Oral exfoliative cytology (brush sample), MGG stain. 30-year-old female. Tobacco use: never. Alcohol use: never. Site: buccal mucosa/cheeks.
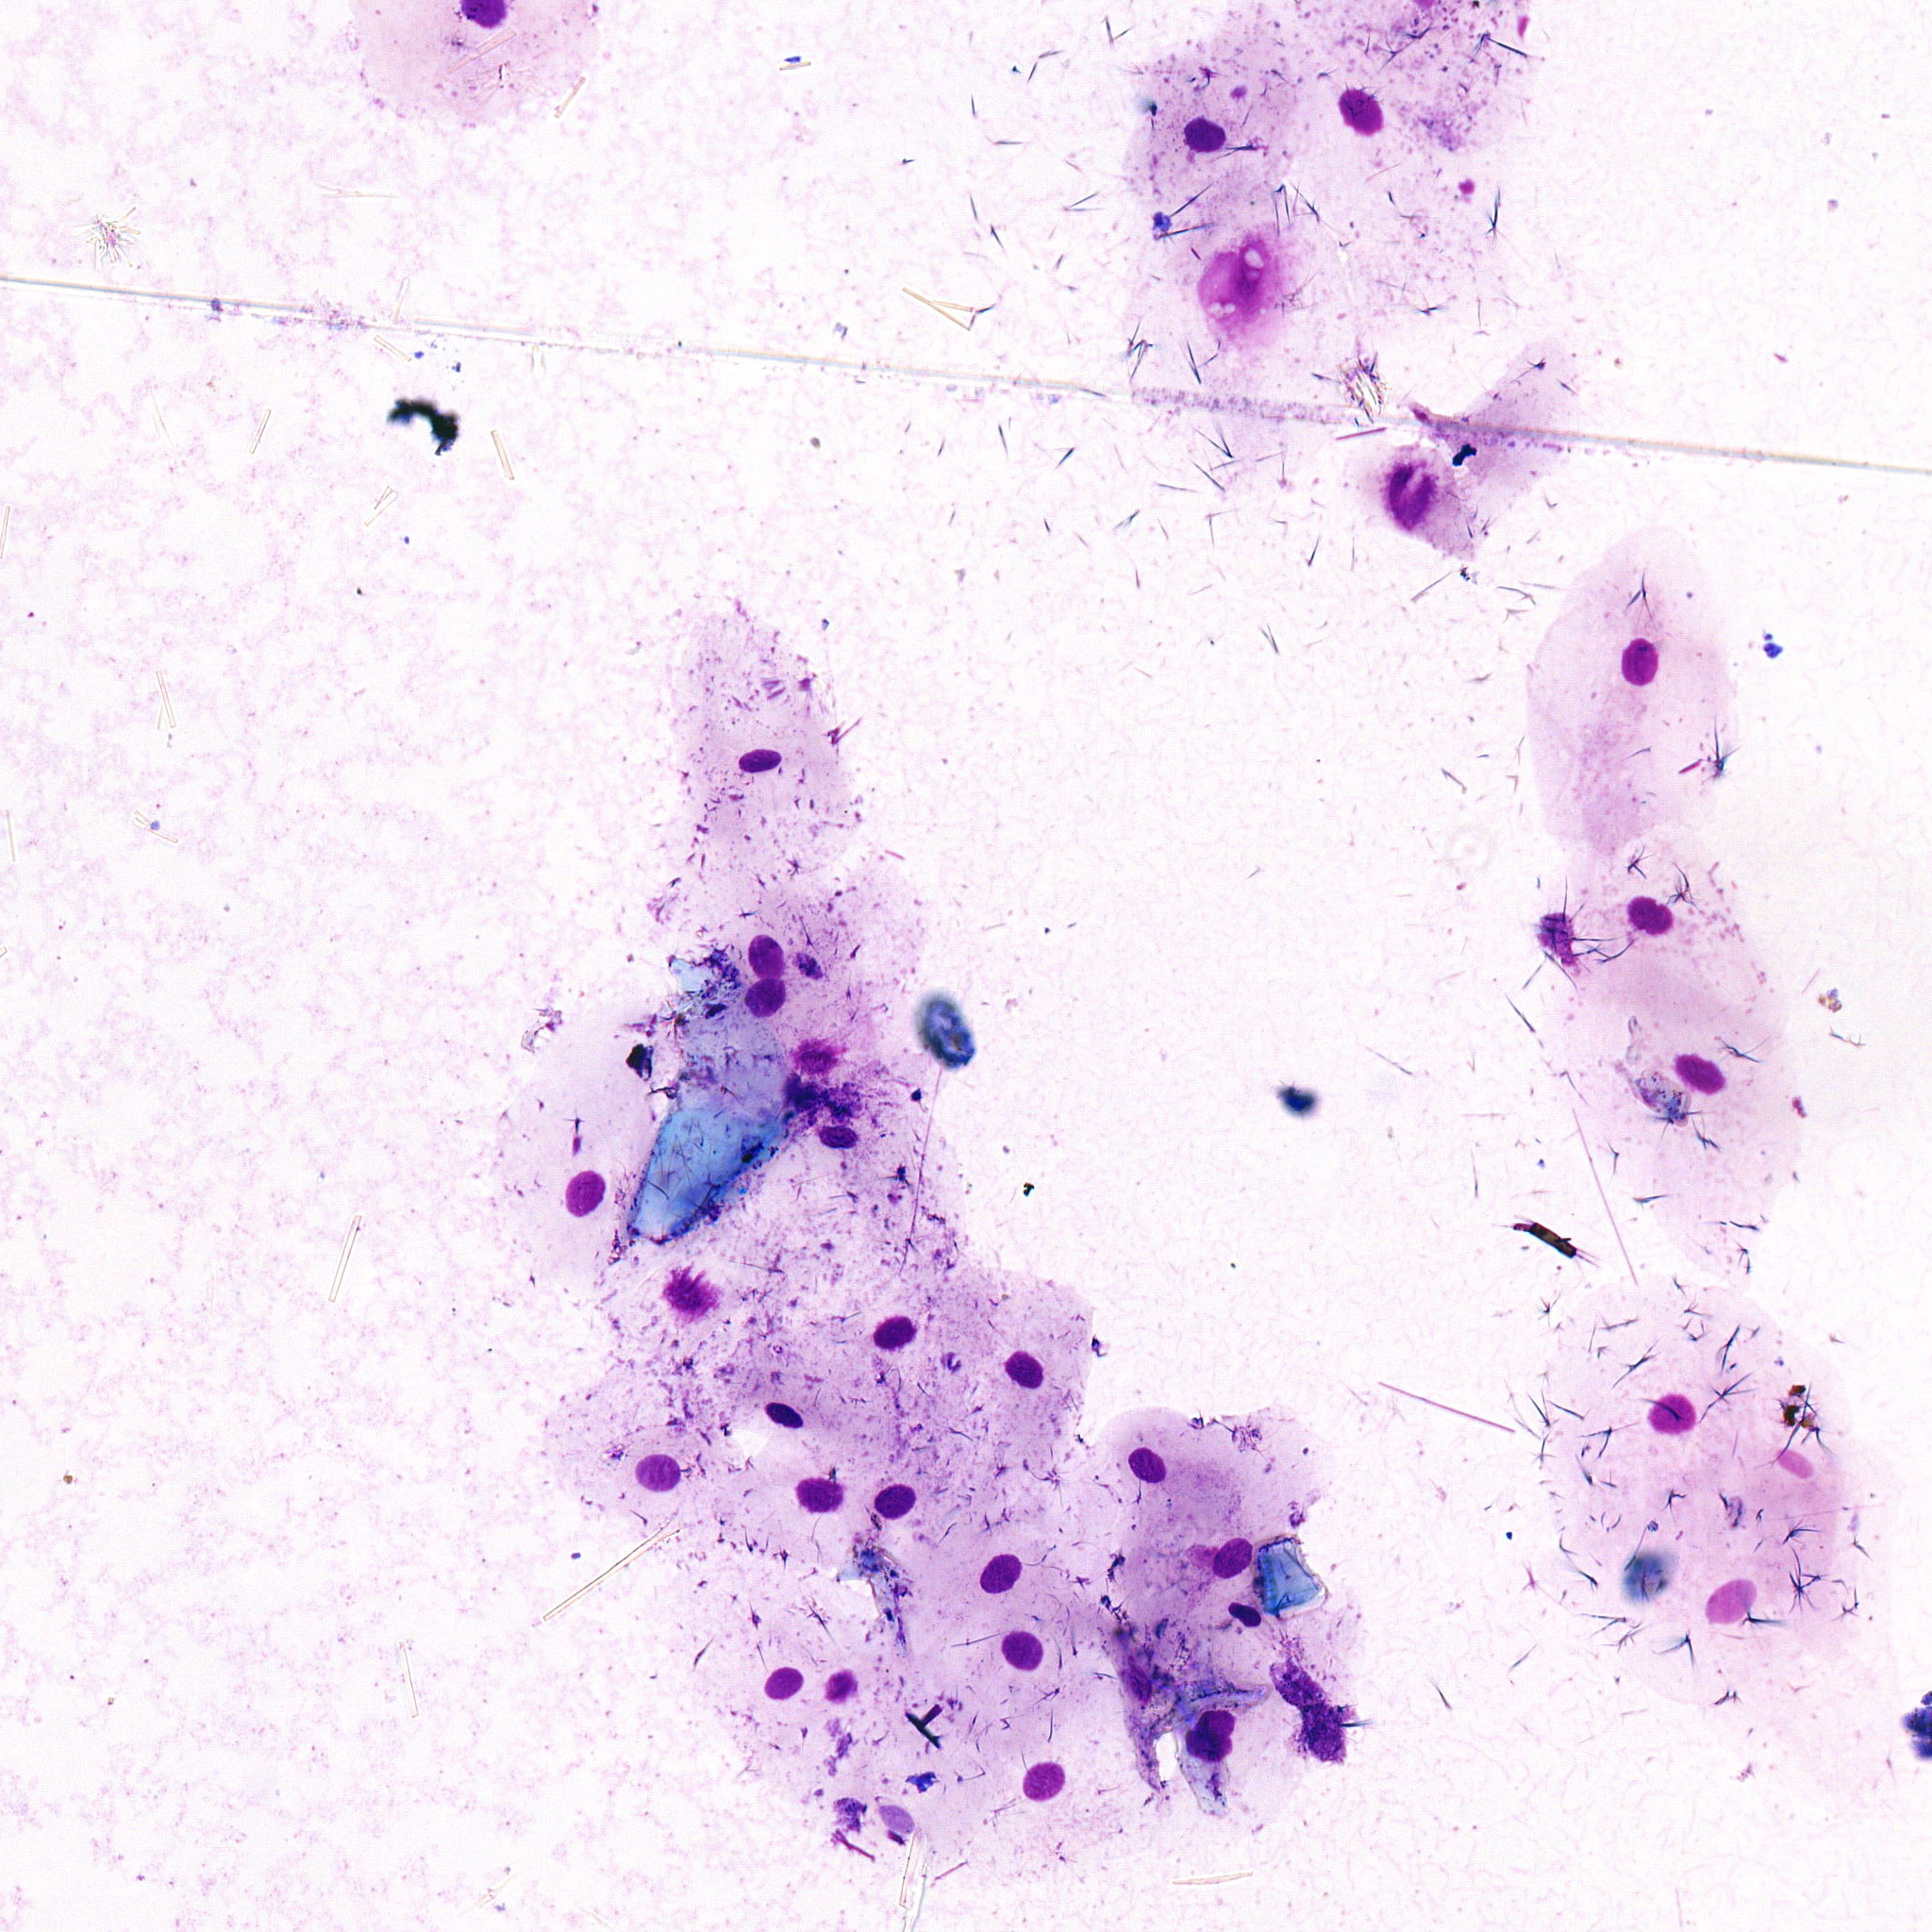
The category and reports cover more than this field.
Sample category I (scale I to IV): benign squamous cells without atypia.
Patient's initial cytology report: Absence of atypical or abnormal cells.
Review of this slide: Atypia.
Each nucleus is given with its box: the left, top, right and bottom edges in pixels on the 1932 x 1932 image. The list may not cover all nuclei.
Nuclei: left=459, top=0, right=508, bottom=29; left=1339, top=89, right=1384, bottom=137; left=1185, top=117, right=1226, bottom=154; left=1622, top=639, right=1658, bottom=687; left=738, top=748, right=783, bottom=774; left=1625, top=895, right=1674, bottom=937; left=749, top=935, right=785, bottom=978; left=791, top=952, right=823, bottom=981; left=745, top=979, right=788, bottom=1018; left=1673, top=1054, right=1726, bottom=1096; left=819, top=1126, right=858, bottom=1149; left=566, top=1170, right=606, bottom=1218; left=872, top=1316, right=914, bottom=1351; left=1005, top=1349, right=1044, bottom=1391; left=1648, top=1393, right=1696, bottom=1436; left=764, top=1402, right=803, bottom=1429; left=1777, top=1449, right=1813, bottom=1478; left=1127, top=1447, right=1167, bottom=1484; left=635, top=1454, right=680, bottom=1492; left=796, top=1476, right=845, bottom=1514; left=874, top=1483, right=916, bottom=1520; left=1213, top=1538, right=1254, bottom=1579; left=980, top=1553, right=1021, bottom=1595; left=1706, top=1579, right=1756, bottom=1624; left=1226, top=1602, right=1261, bottom=1628; left=1001, top=1630, right=1044, bottom=1673; left=1120, top=1657, right=1152, bottom=1702; left=764, top=1666, right=803, bottom=1700; left=823, top=1670, right=858, bottom=1705; left=1186, top=1710, right=1234, bottom=1767; left=1022, top=1761, right=1066, bottom=1802; left=877, top=1803, right=915, bottom=1834